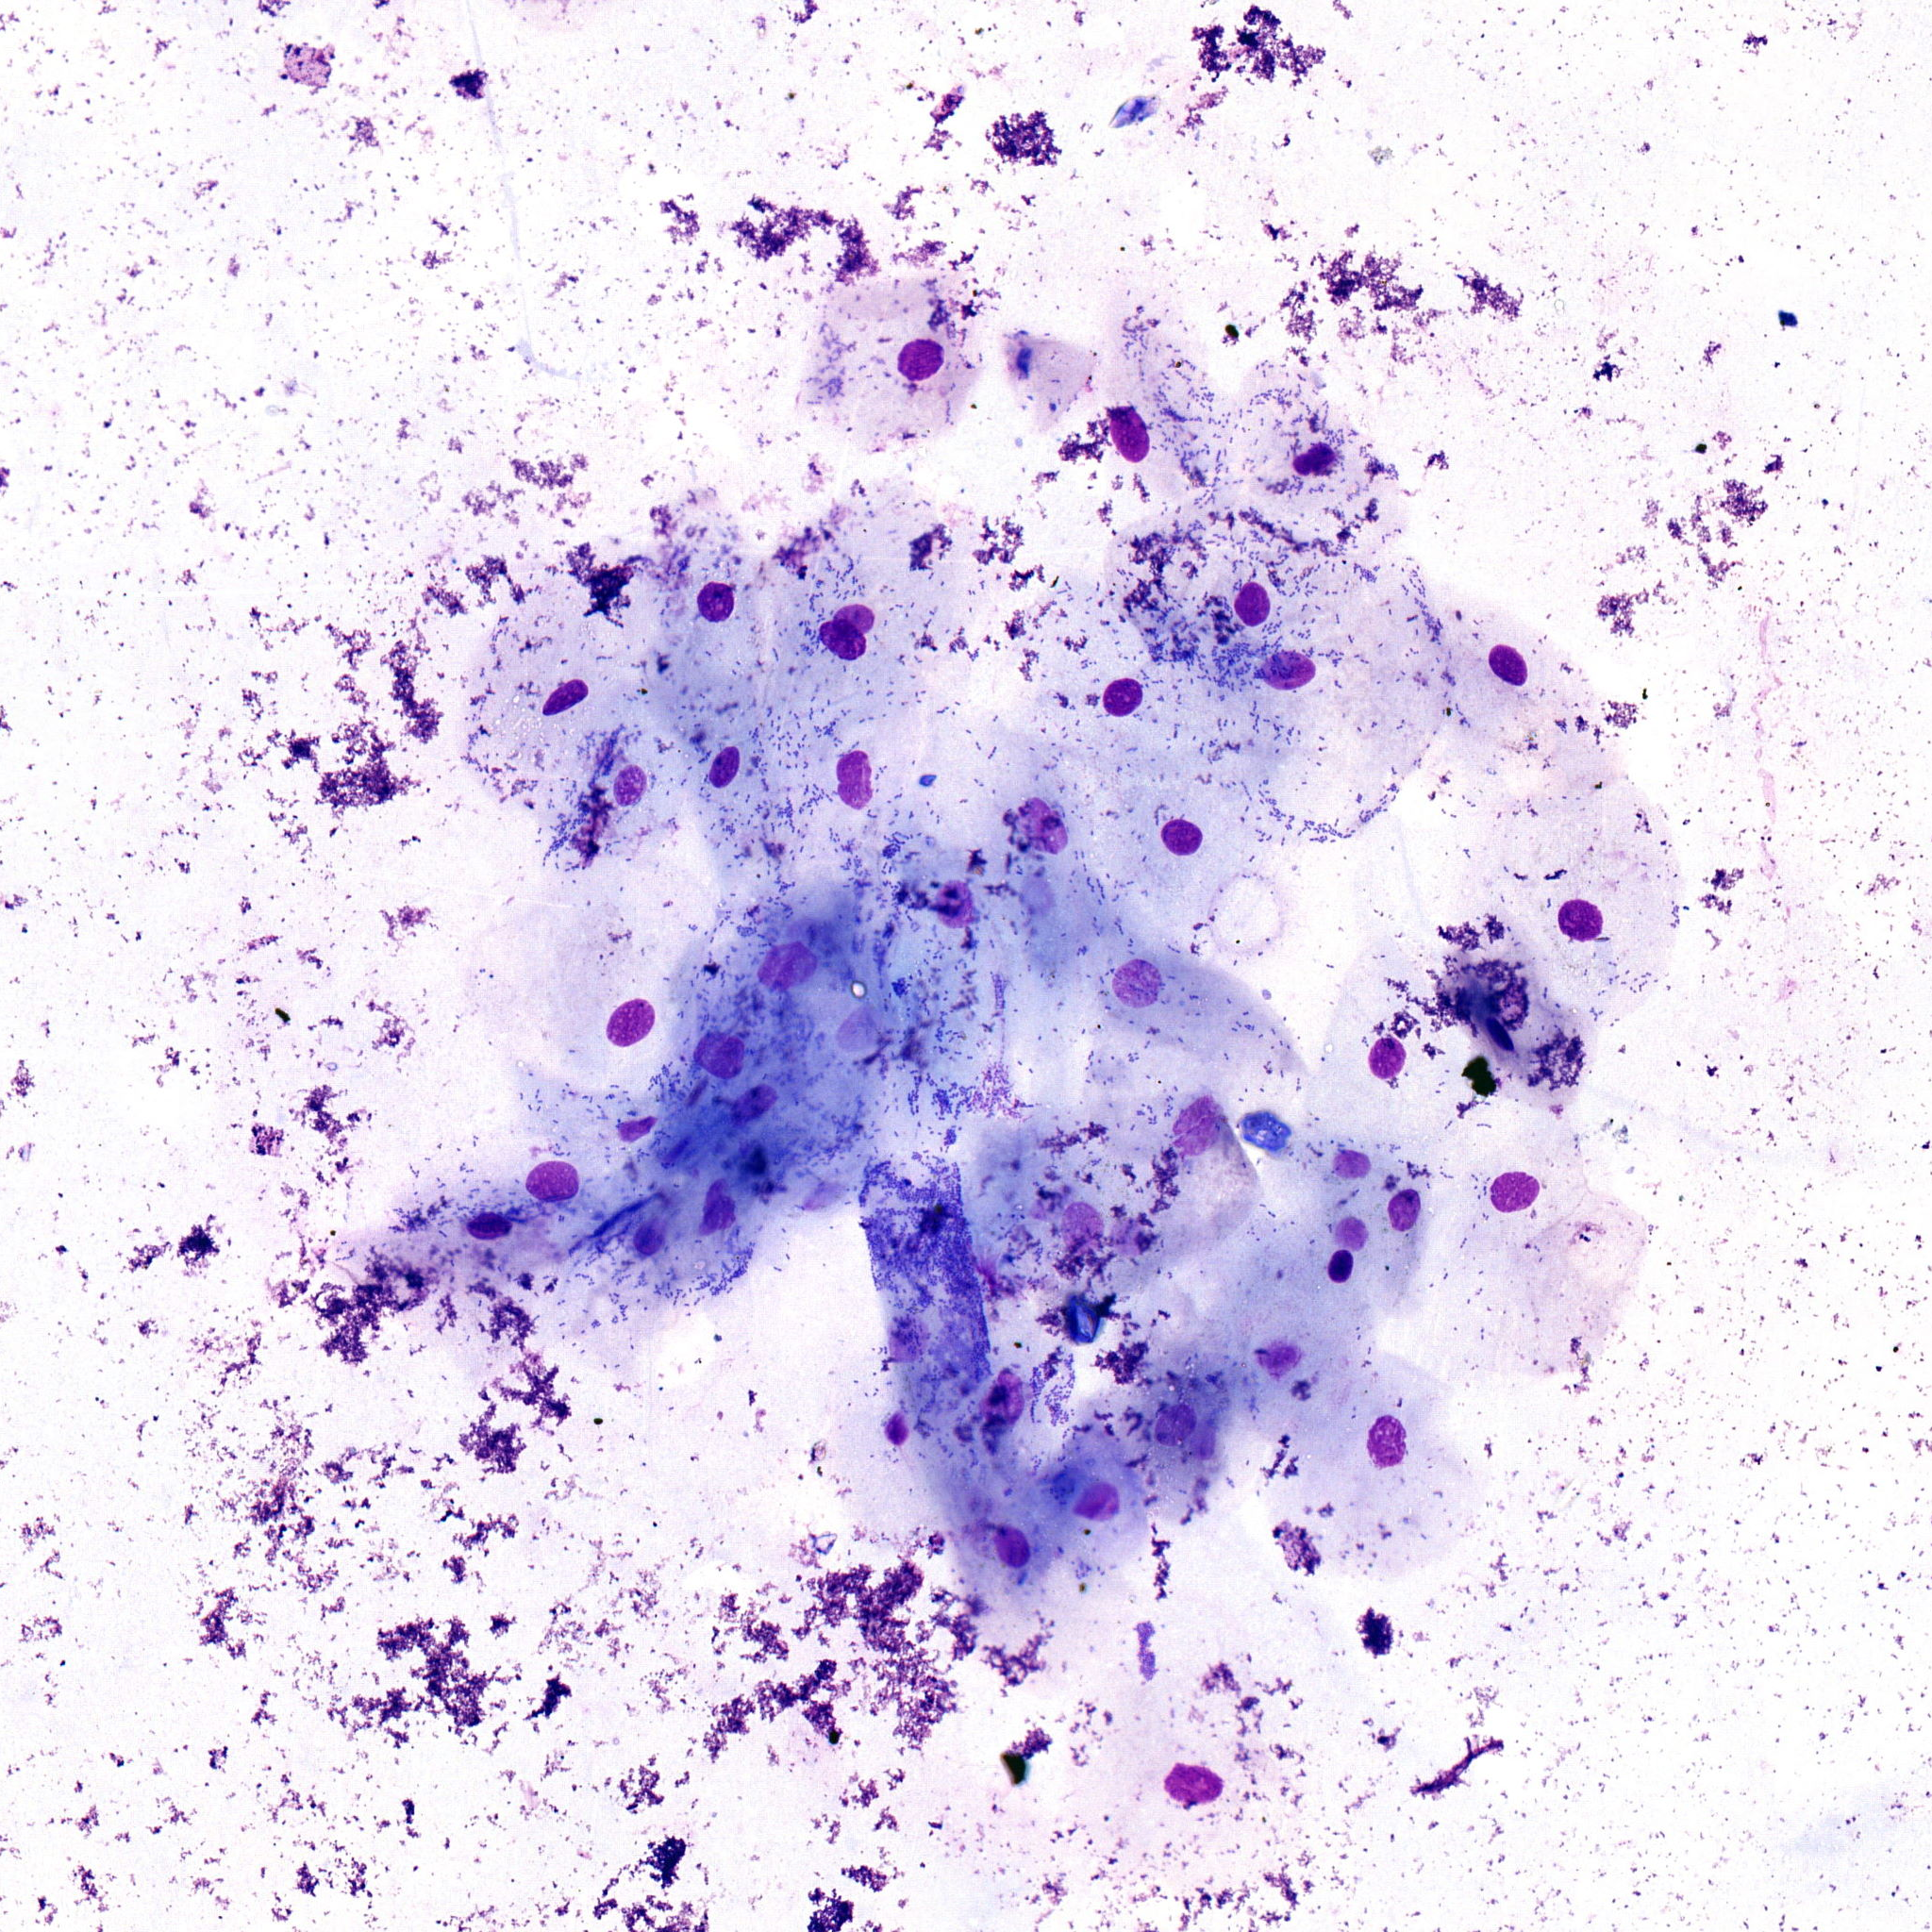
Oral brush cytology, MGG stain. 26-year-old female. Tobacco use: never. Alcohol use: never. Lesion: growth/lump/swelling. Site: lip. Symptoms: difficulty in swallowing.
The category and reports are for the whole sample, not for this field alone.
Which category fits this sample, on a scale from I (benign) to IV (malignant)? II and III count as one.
Category I: normal or benign squamous epithelial cells, no cytological atypia.
First report, for the patient: Mucous extravasation cyst.
Second report, for this slide: Normal.
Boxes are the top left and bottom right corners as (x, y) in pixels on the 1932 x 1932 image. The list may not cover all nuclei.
Nuclei: (898, 339), (943, 379); (1108, 405), (1149, 462); (1303, 444), (1335, 470); (698, 582), (734, 621); (1235, 581), (1270, 627); (820, 619), (867, 659); (1488, 642), (1528, 687); (1263, 651), (1317, 691); (1104, 677), (1142, 716); (543, 681), (589, 715); (709, 745), (741, 789); (837, 752), (872, 787); (614, 764), (647, 807); (1019, 797), (1067, 853); (1160, 819), (1202, 856); (936, 879), (977, 930); (1557, 899), (1604, 941); (1110, 958), (1161, 1007); (606, 998), (655, 1048); (695, 1035), (742, 1075); (1369, 1036), (1407, 1078); (1173, 1093), (1224, 1156); (1332, 1148), (1372, 1179); (525, 1160), (580, 1201); (1491, 1173), (1540, 1212); (1389, 1191), (1420, 1231); (1061, 1202), (1104, 1255); (1256, 1341), (1300, 1379); (980, 1368), (1024, 1425); (1155, 1404), (1195, 1446); (1367, 1414), (1407, 1467); (1074, 1481), (1120, 1521); (993, 1524), (1029, 1567)